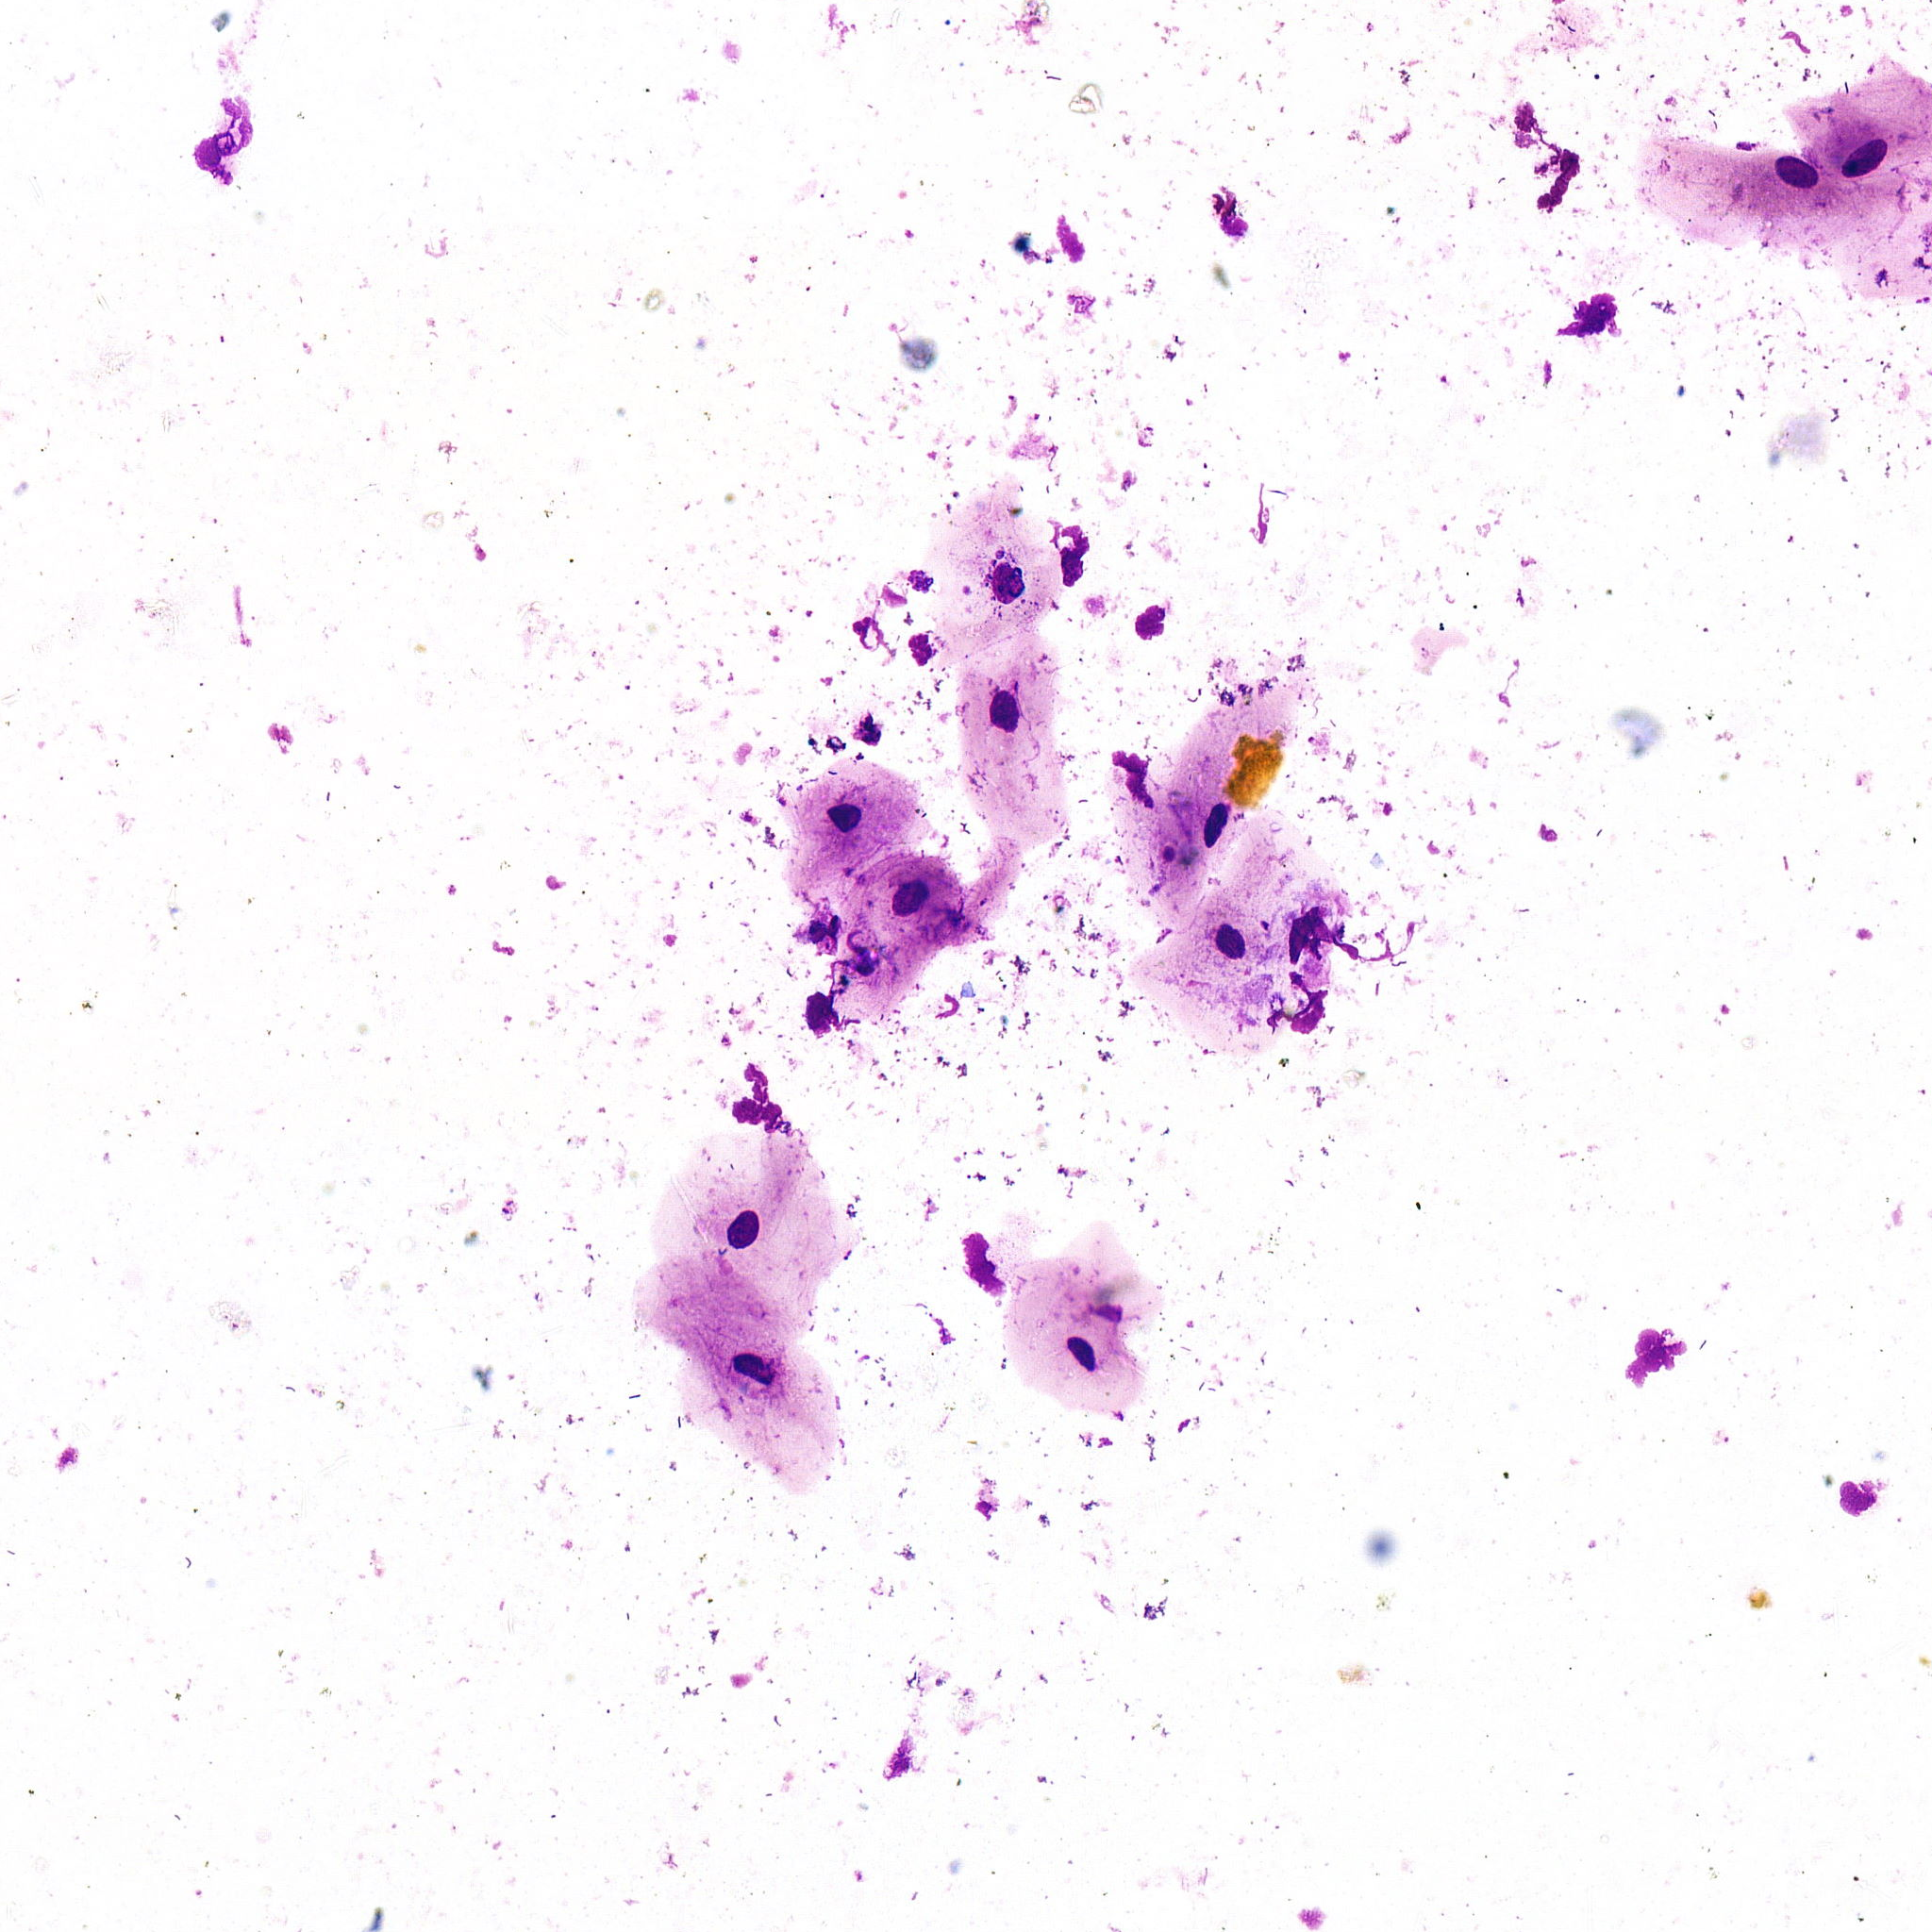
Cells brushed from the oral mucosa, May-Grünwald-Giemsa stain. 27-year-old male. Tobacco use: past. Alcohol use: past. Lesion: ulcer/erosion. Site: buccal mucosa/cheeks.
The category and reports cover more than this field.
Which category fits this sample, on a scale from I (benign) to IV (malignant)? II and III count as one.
Category I: normal or benign squamous epithelial cells, no cytological atypia.
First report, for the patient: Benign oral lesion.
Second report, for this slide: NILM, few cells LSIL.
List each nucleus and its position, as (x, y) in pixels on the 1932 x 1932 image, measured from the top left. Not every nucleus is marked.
Nuclei: (1864, 159); (1795, 172); (1008, 583); (1004, 712); (844, 818); (1215, 825); (910, 898); (1230, 941); (743, 1229); (1081, 1354); (754, 1368)